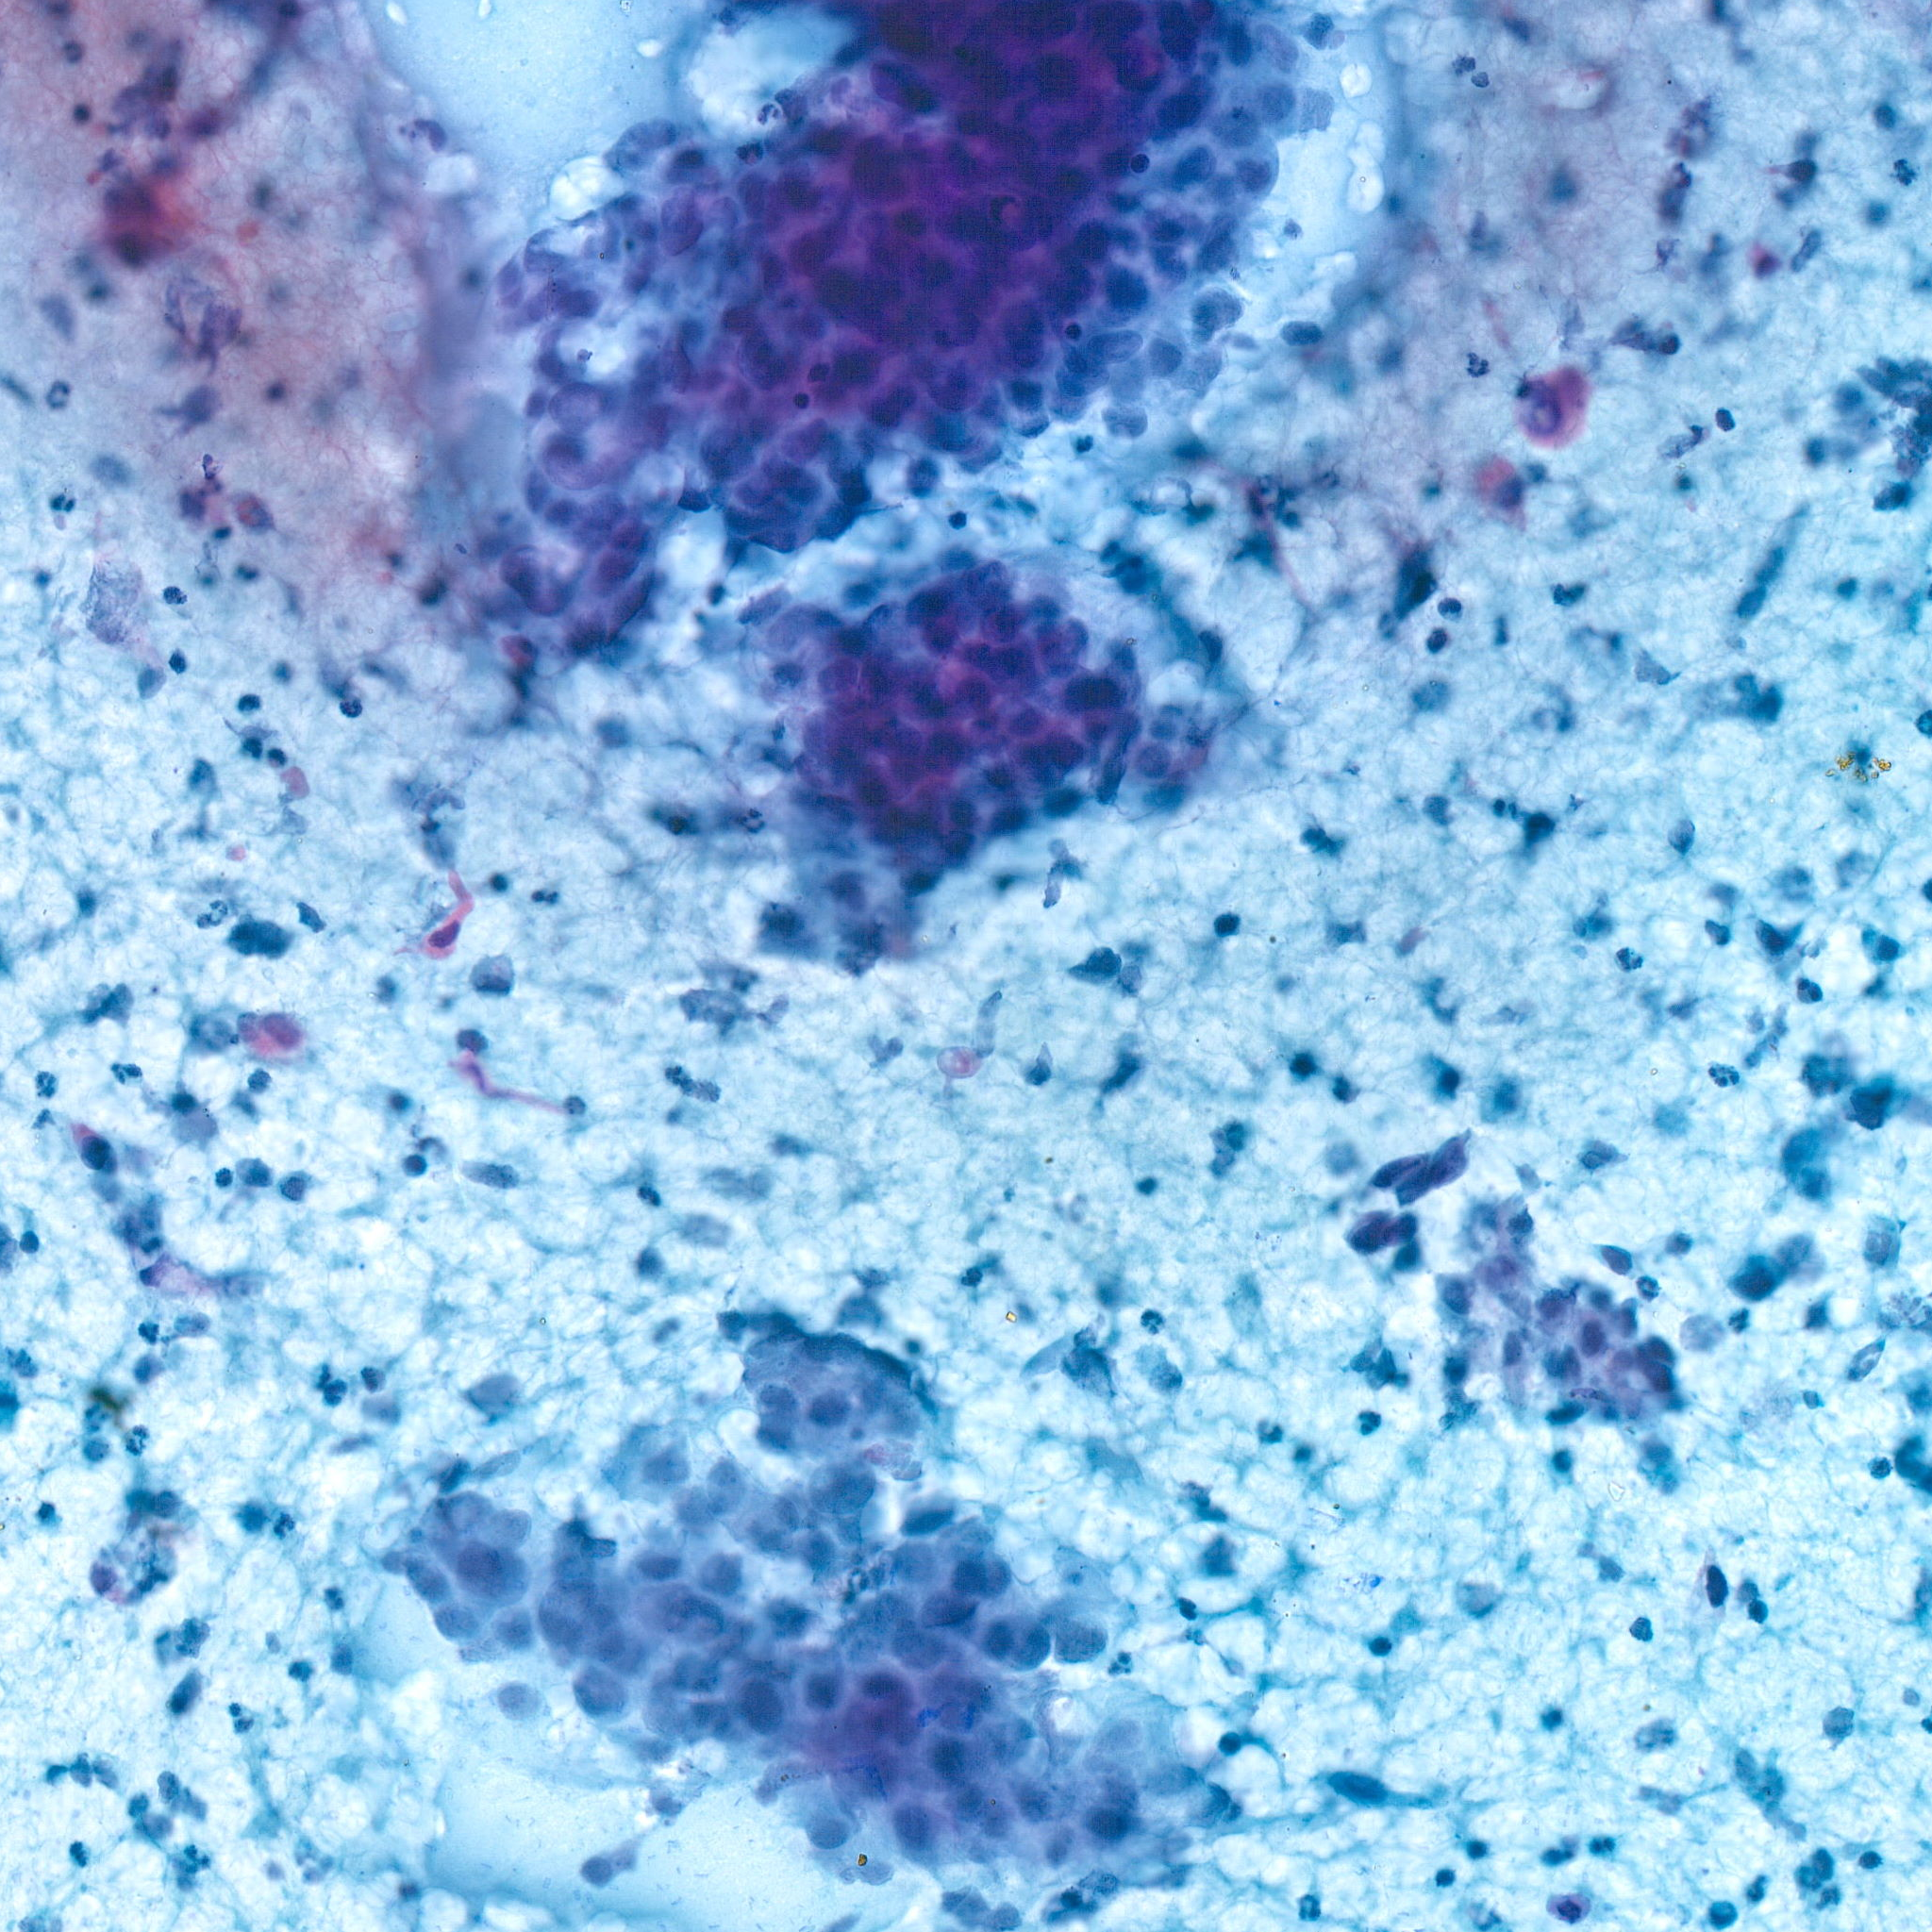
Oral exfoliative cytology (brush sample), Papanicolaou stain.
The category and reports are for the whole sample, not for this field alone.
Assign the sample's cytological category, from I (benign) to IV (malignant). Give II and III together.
Category IV: malignant cells with marked atypia.
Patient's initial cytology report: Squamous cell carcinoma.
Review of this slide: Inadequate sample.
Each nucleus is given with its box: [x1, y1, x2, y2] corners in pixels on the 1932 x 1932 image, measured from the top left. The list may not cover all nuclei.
Nuclei: [1094, 0, 1141, 40]; [1157, 0, 1206, 69]; [1112, 42, 1162, 95]; [1038, 55, 1076, 102]; [870, 61, 903, 105]; [1158, 76, 1213, 127]; [855, 135, 904, 203]; [774, 167, 823, 215]; [662, 195, 705, 256]; [1075, 222, 1110, 260]; [793, 218, 845, 270]; [1052, 253, 1093, 316]; [814, 264, 898, 340]; [721, 308, 761, 330]; [1004, 304, 1044, 368]; [741, 331, 781, 392]; [931, 357, 977, 416]; [871, 377, 915, 426]; [551, 384, 602, 434]; [783, 418, 830, 460]; [700, 430, 759, 482]; [908, 457, 940, 496]; [763, 455, 821, 506]; [597, 521, 648, 591]; [503, 555, 567, 614]; [907, 587, 955, 625]; [924, 614, 965, 655]; [961, 640, 1039, 693]; [1065, 678, 1121, 712]; [866, 721, 918, 778]; [928, 730, 971, 774]; [1012, 732, 1086, 784]; [1633, 1340, 1673, 1392]; [809, 1390, 849, 1424]; [758, 1386, 797, 1452]; [803, 1461, 874, 1516]; [443, 1492, 491, 1535]; [483, 1509, 534, 1548]; [956, 1553, 1011, 1597]; [401, 1553, 450, 1601]; [463, 1549, 525, 1605]; [920, 1592, 974, 1624]; [658, 1584, 722, 1644]; [540, 1577, 592, 1652]; [433, 1607, 481, 1643]; [580, 1602, 622, 1656]; [987, 1619, 1050, 1671]; [894, 1622, 945, 1673]; [576, 1665, 624, 1716]; [804, 1671, 843, 1714]; [924, 1675, 992, 1728]; [844, 1673, 908, 1734]; [739, 1682, 788, 1735]; [929, 1733, 969, 1788]; [844, 1744, 901, 1803]; [1092, 1807, 1131, 1840]; [806, 1816, 851, 1850]; [897, 1807, 938, 1872]